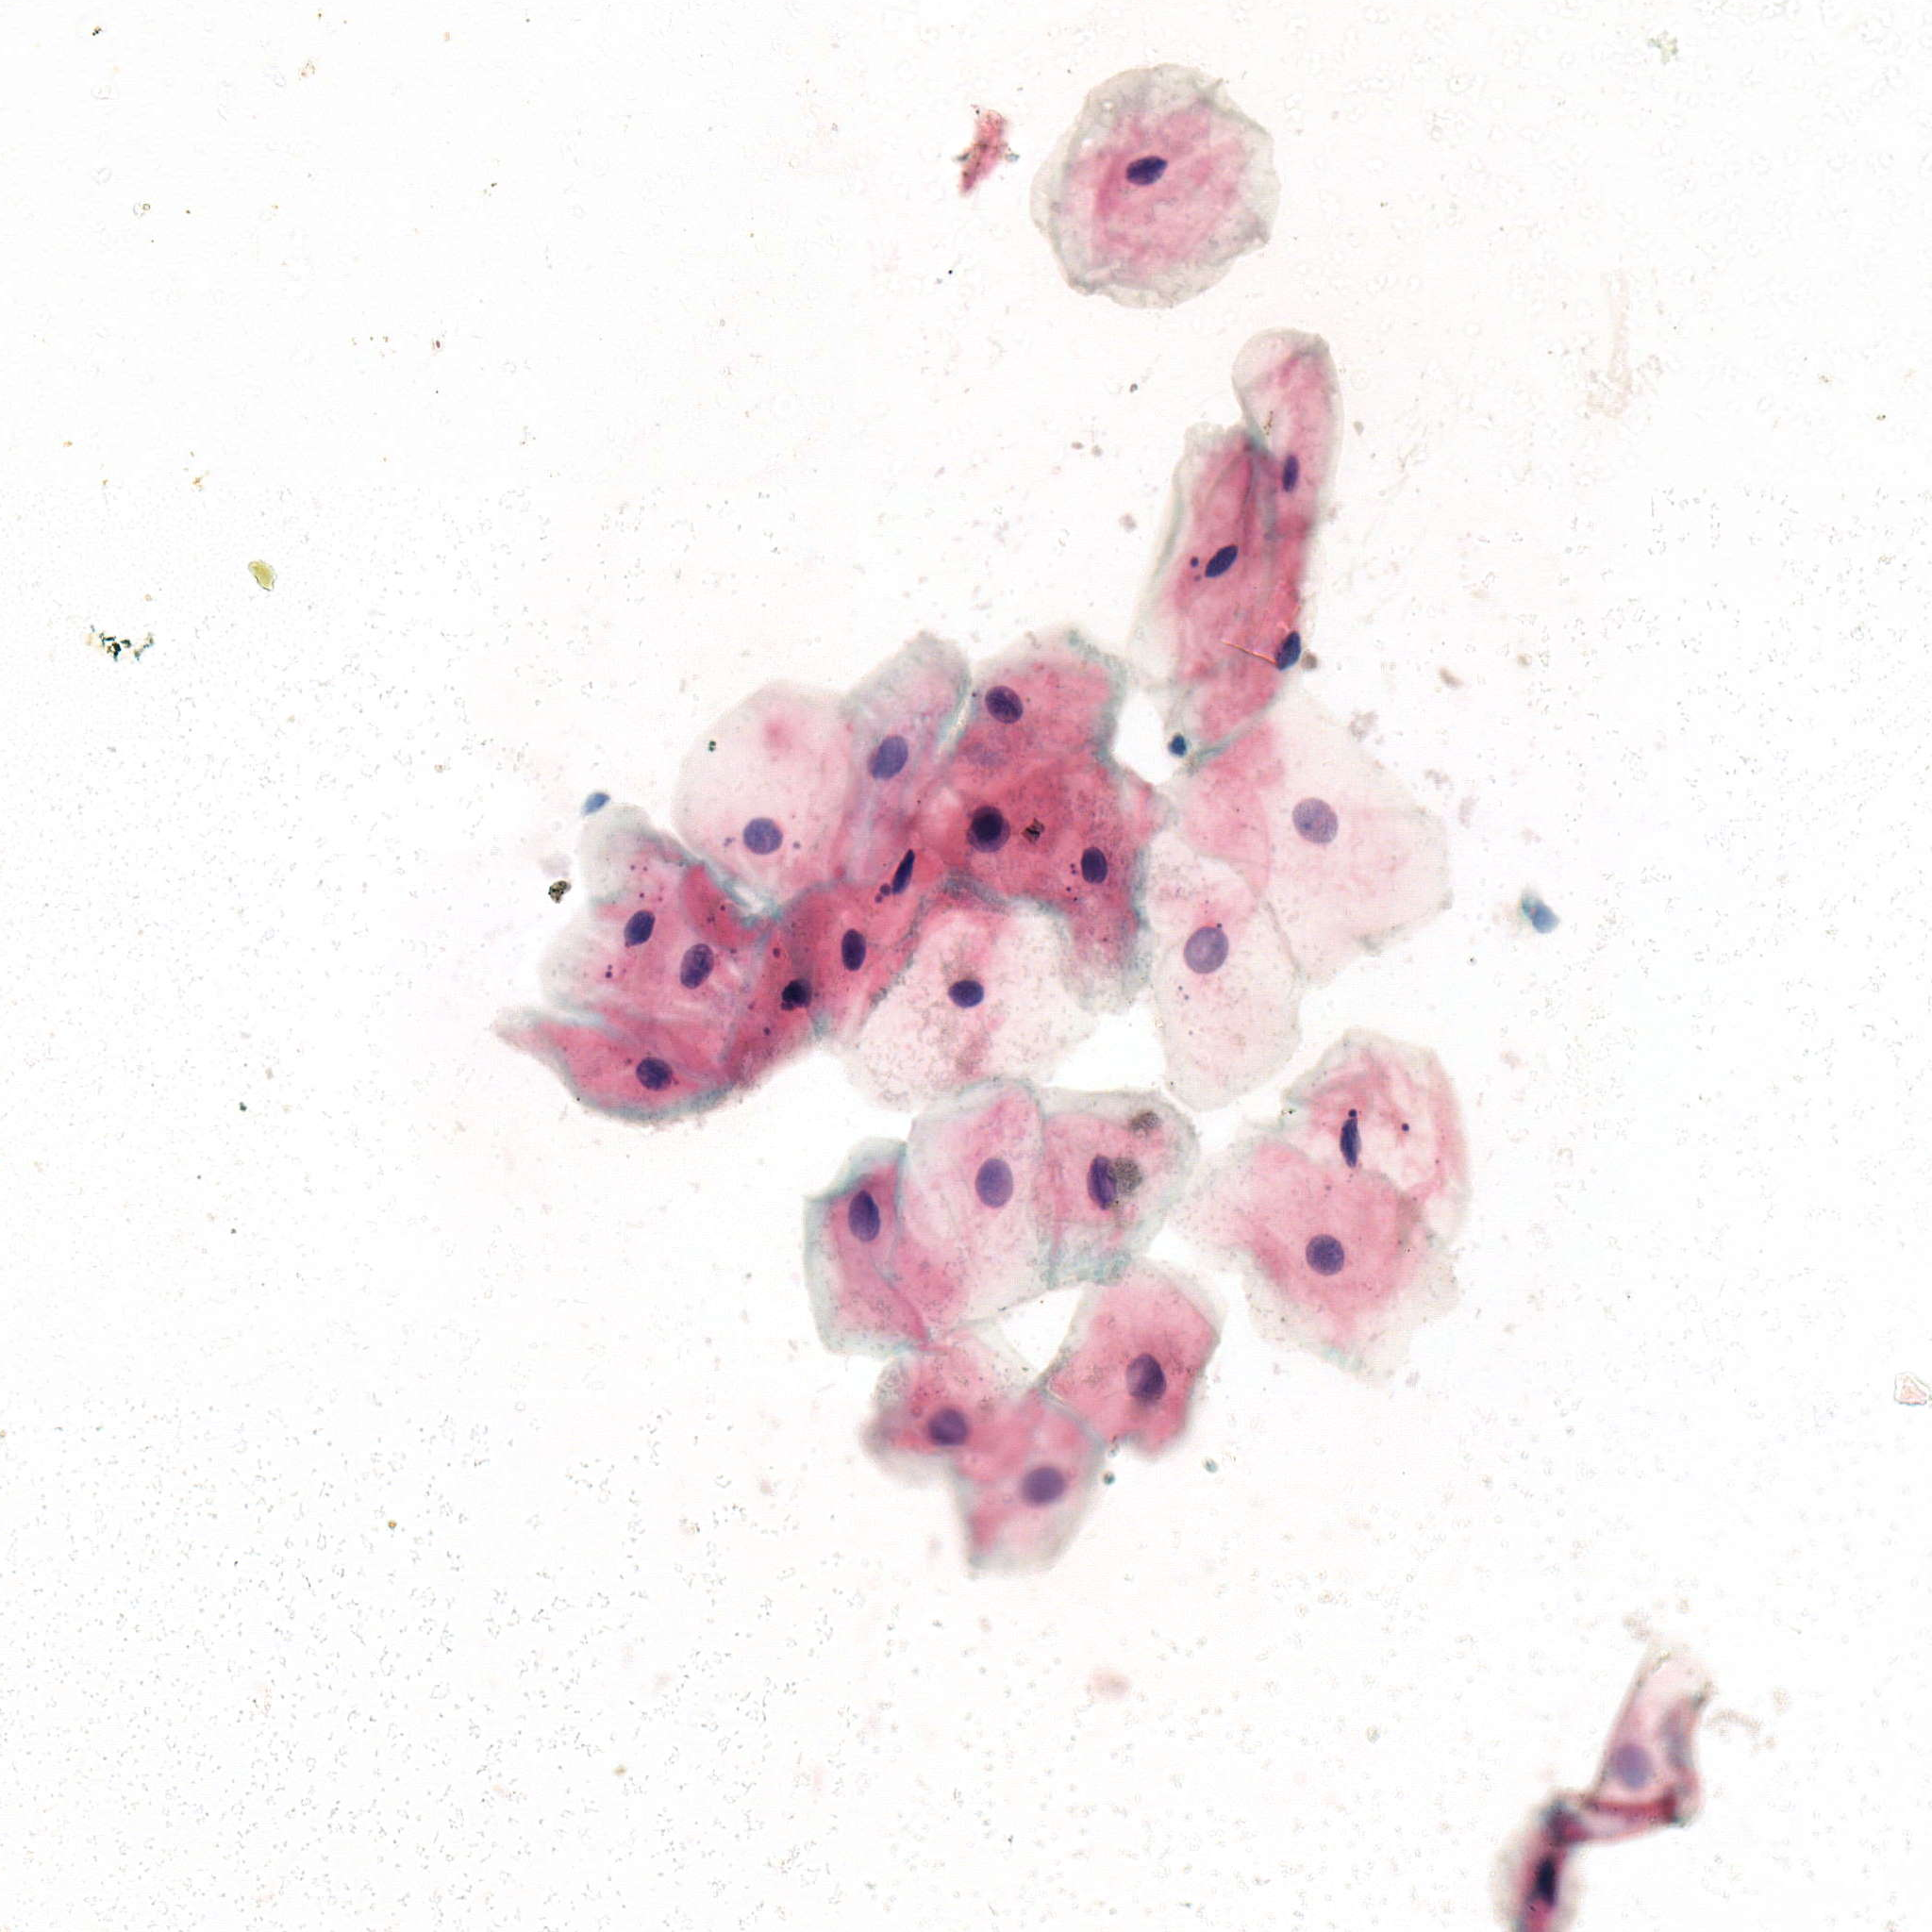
Oral exfoliative cytology (brush sample), Papanicolaou stain.
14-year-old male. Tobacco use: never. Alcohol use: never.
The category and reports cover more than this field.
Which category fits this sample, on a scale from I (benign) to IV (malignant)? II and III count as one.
Category I: benign squamous cells without atypia.
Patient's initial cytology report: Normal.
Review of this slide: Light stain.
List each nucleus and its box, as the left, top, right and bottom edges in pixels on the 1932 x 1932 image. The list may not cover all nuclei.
Nuclei: left=1124, top=156, right=1167, bottom=185; left=1281, top=455, right=1298, bottom=491; left=1205, top=545, right=1239, bottom=577; left=985, top=686, right=1024, bottom=723; left=870, top=734, right=908, bottom=779; left=1291, top=796, right=1338, bottom=842; left=969, top=808, right=1008, bottom=852; left=744, top=818, right=781, bottom=855; left=1080, top=846, right=1108, bottom=883; left=625, top=910, right=654, bottom=944; left=1183, top=924, right=1228, bottom=973; left=841, top=930, right=865, bottom=969; left=679, top=943, right=713, bottom=988; left=948, top=980, right=983, bottom=1008; left=638, top=1058, right=671, bottom=1091; left=1341, top=1119, right=1361, bottom=1165; left=1086, top=1155, right=1116, bottom=1208; left=974, top=1158, right=1012, bottom=1207; left=848, top=1190, right=880, bottom=1241; left=1306, top=1234, right=1343, bottom=1274; left=1125, top=1354, right=1166, bottom=1399; left=926, top=1407, right=968, bottom=1447; left=1024, top=1469, right=1064, bottom=1506